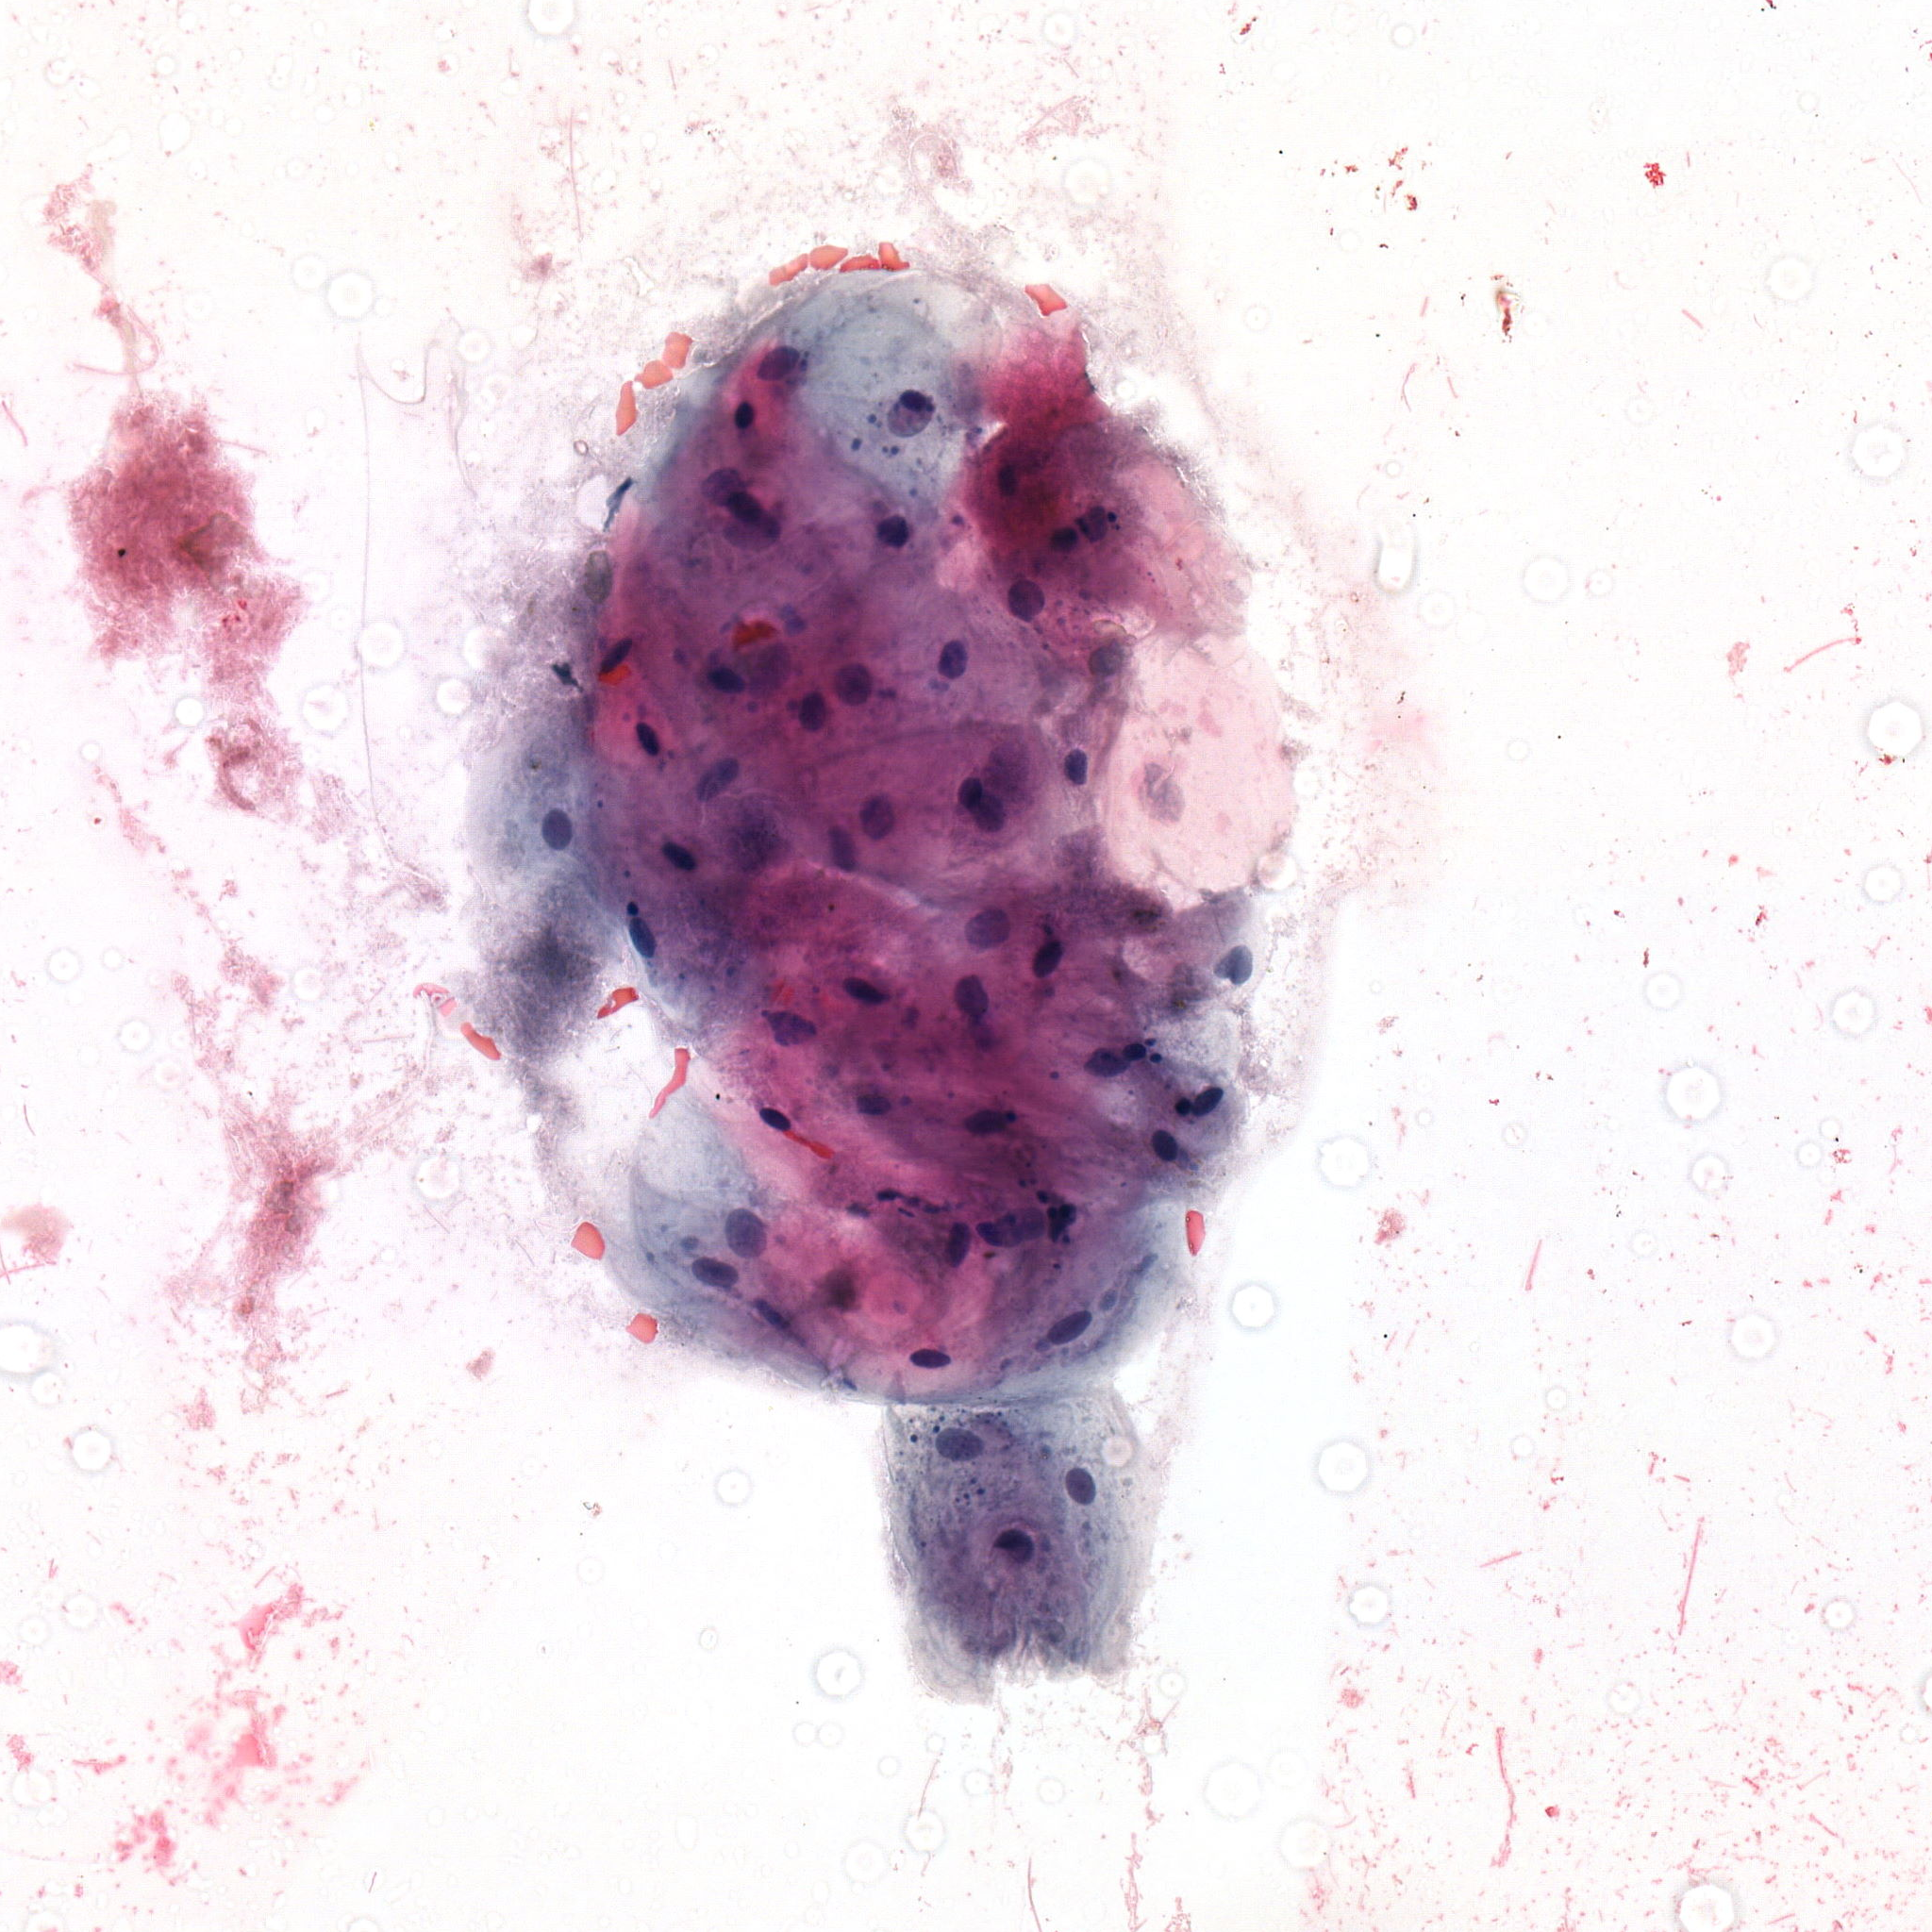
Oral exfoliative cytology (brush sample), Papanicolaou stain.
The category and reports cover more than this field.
Sample category II or III (scale I to IV): mild changes up to atypical or suspicious cells, not definitely malignant.
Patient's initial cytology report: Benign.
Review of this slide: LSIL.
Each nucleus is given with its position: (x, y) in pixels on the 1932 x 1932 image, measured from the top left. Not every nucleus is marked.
Nuclei: (779, 363); (911, 414); (722, 486); (1093, 525); (893, 531); (751, 532); (1026, 600); (617, 655); (952, 659); (1105, 661); (771, 671); (726, 680); (853, 685); (812, 712); (646, 738); (1076, 766); (715, 780); (970, 792); (1158, 797); (988, 813); (877, 816); (557, 829); (843, 848); (679, 856); (988, 928); (643, 938); (1047, 957); (1233, 965); (865, 991); (971, 995); (790, 1028); (983, 1034); (1106, 1063); (1207, 1102); (873, 1105); (775, 1119); (990, 1122); (1165, 1146); (1010, 1228); (746, 1232); (959, 1244); (715, 1272); (1069, 1327); (931, 1358); (960, 1443); (1081, 1486); (1013, 1547)